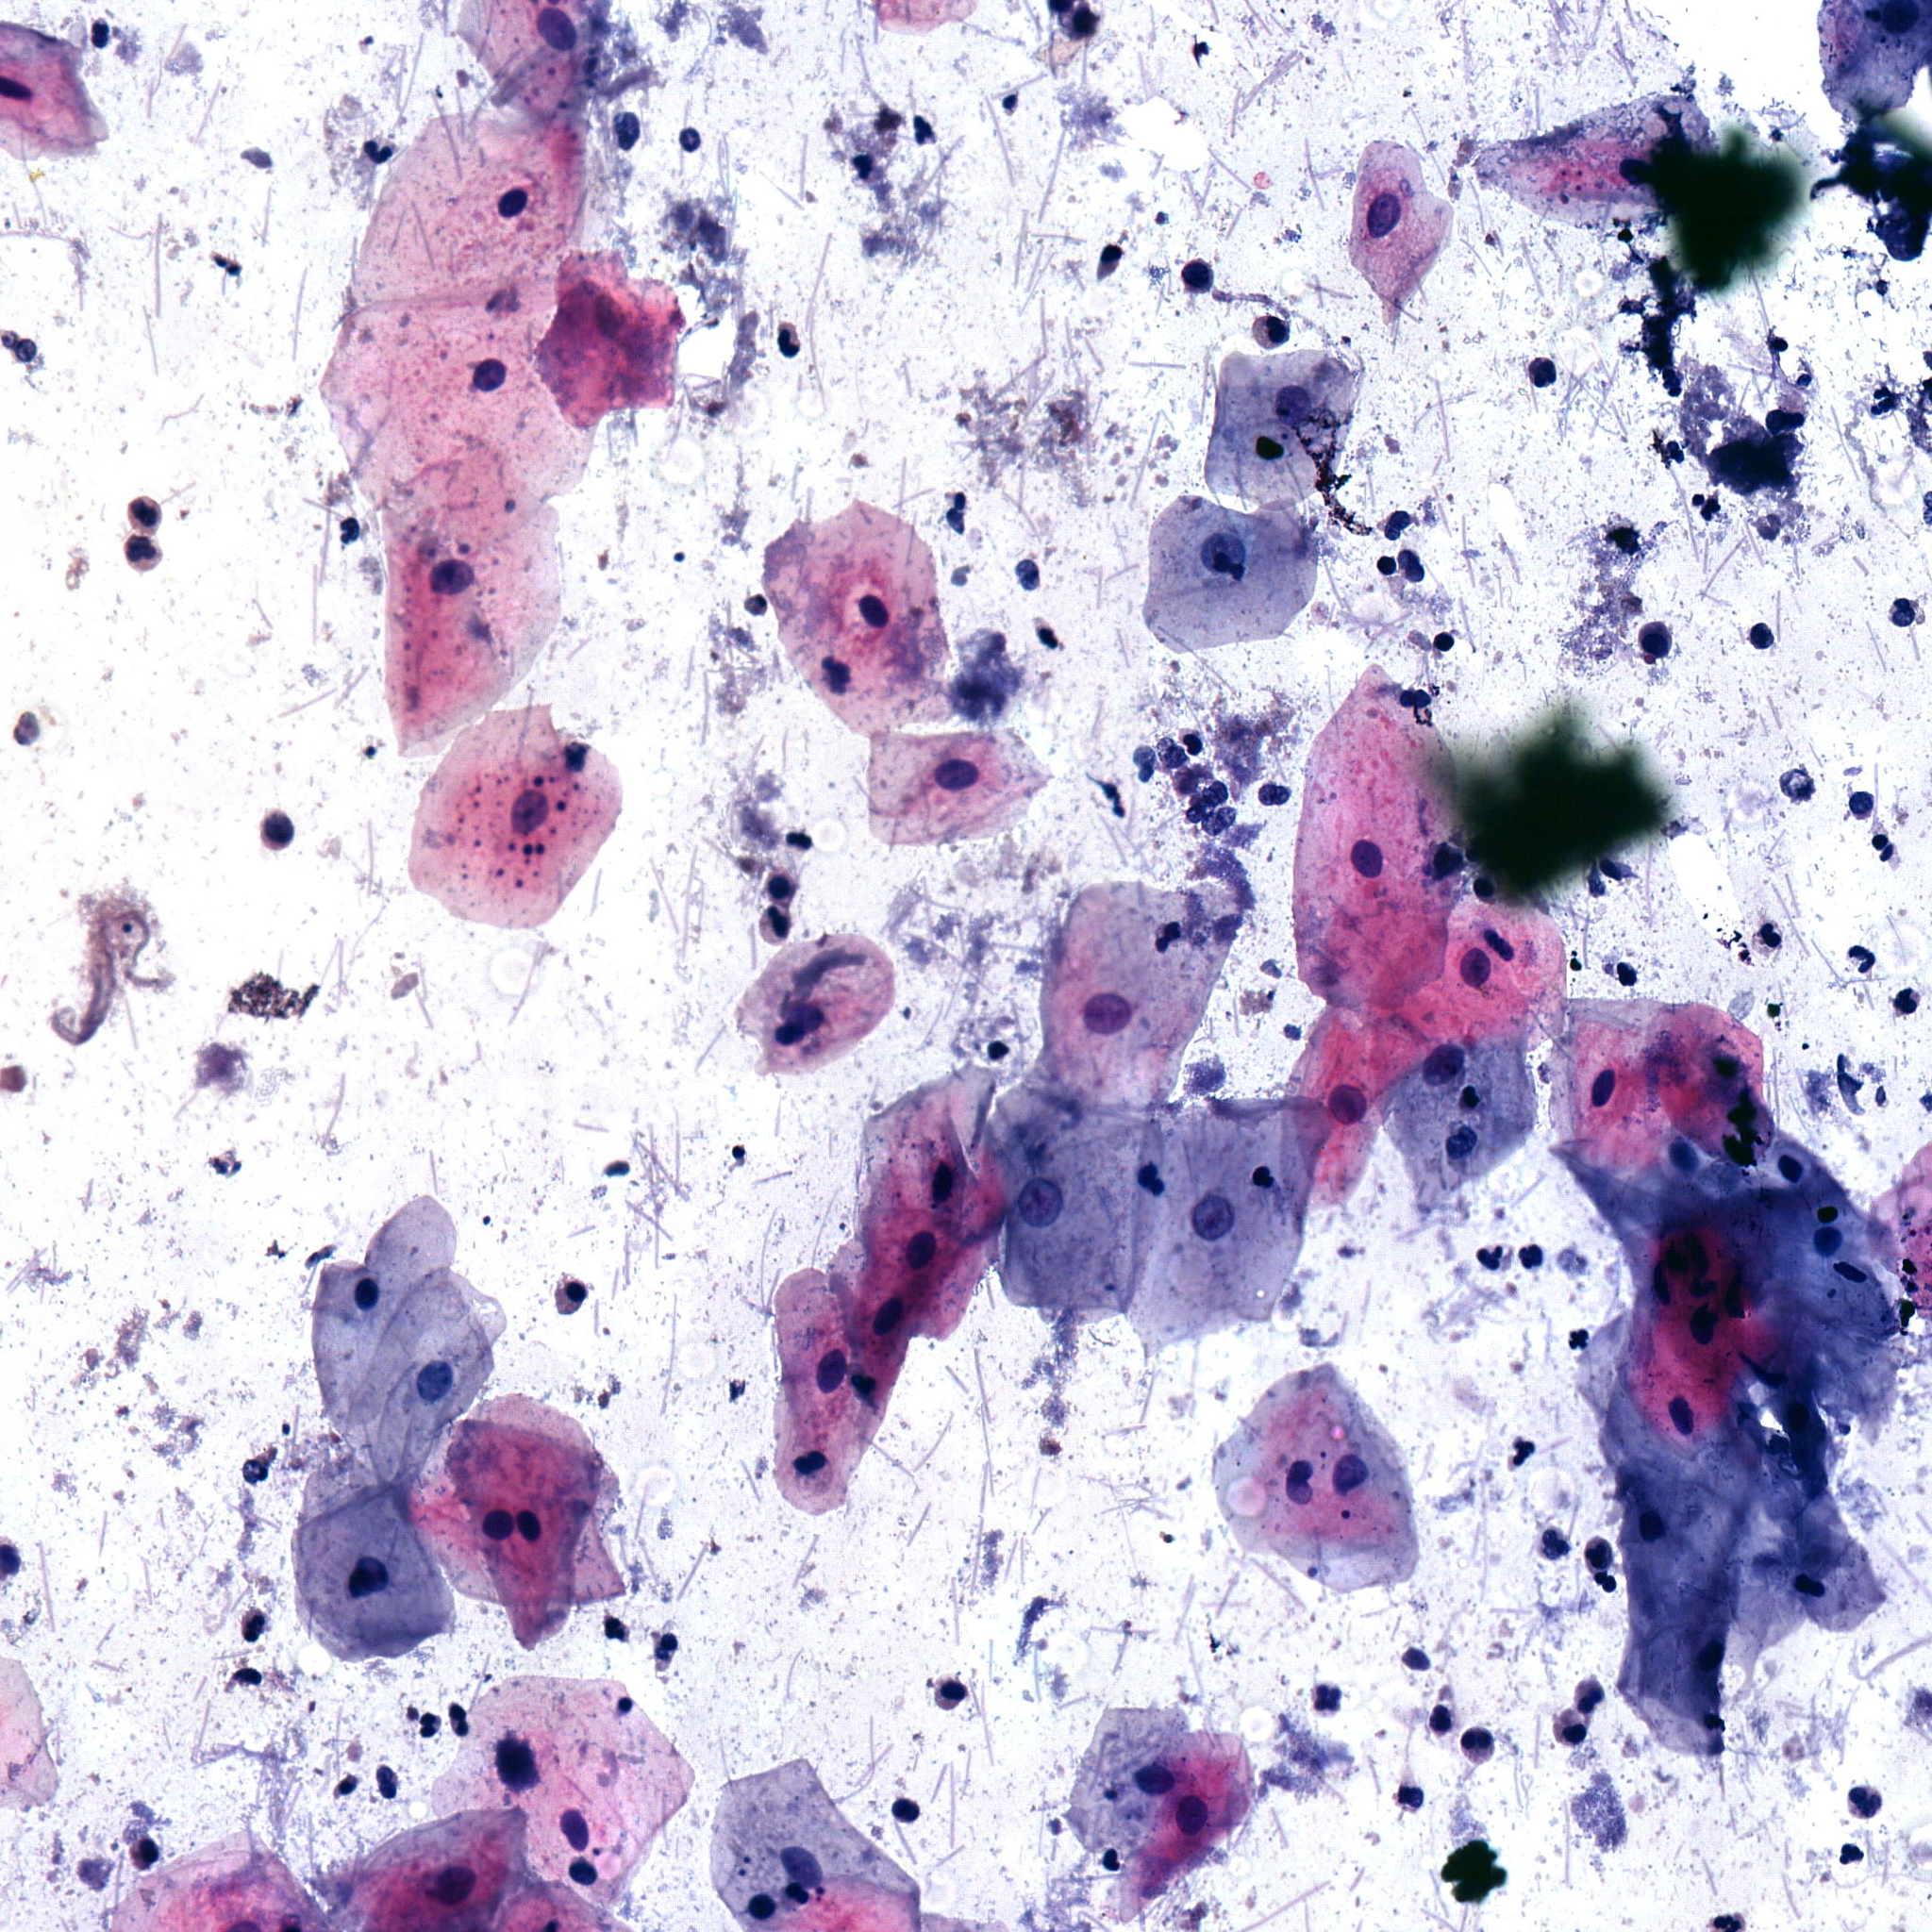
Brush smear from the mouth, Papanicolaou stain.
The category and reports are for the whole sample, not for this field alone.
Sample category I (scale I to IV): normal or benign squamous epithelial cells, no cytological atypia.
Patient's initial cytology report: Normal.
Review of this slide: NILM.
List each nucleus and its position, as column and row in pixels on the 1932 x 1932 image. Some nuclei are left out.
Nuclei: column 1902, row 16; column 557, row 30; column 16, row 89; column 1635, row 171; column 512, row 204; column 1385, row 216; column 610, row 317; column 491, row 375; column 1293, row 405; column 1224, row 554; column 452, row 578; column 874, row 612; column 958, row 774; column 529, row 810; column 1367, row 859; column 1476, row 966; column 1109, row 1012; column 800, row 1024; column 1443, row 1064; column 1603, row 1088; column 1348, row 1104; column 1462, row 1142; column 1684, row 1156; column 1790, row 1169; column 942, row 1182; column 1040, row 1202; column 1214, row 1216; column 1827, row 1242; column 921, row 1250; column 367, row 1295; column 887, row 1316; column 1702, row 1327; column 831, row 1370; column 435, row 1381; column 1681, row 1415; column 1799, row 1418; column 1350, row 1476; column 1299, row 1483; column 498, row 1525; column 529, row 1526; column 1652, row 1526; column 369, row 1577; column 1711, row 1657; column 516, row 1765; column 1154, row 1780; column 1192, row 1815; column 574, row 1830; column 803, row 1868; column 456, row 1886